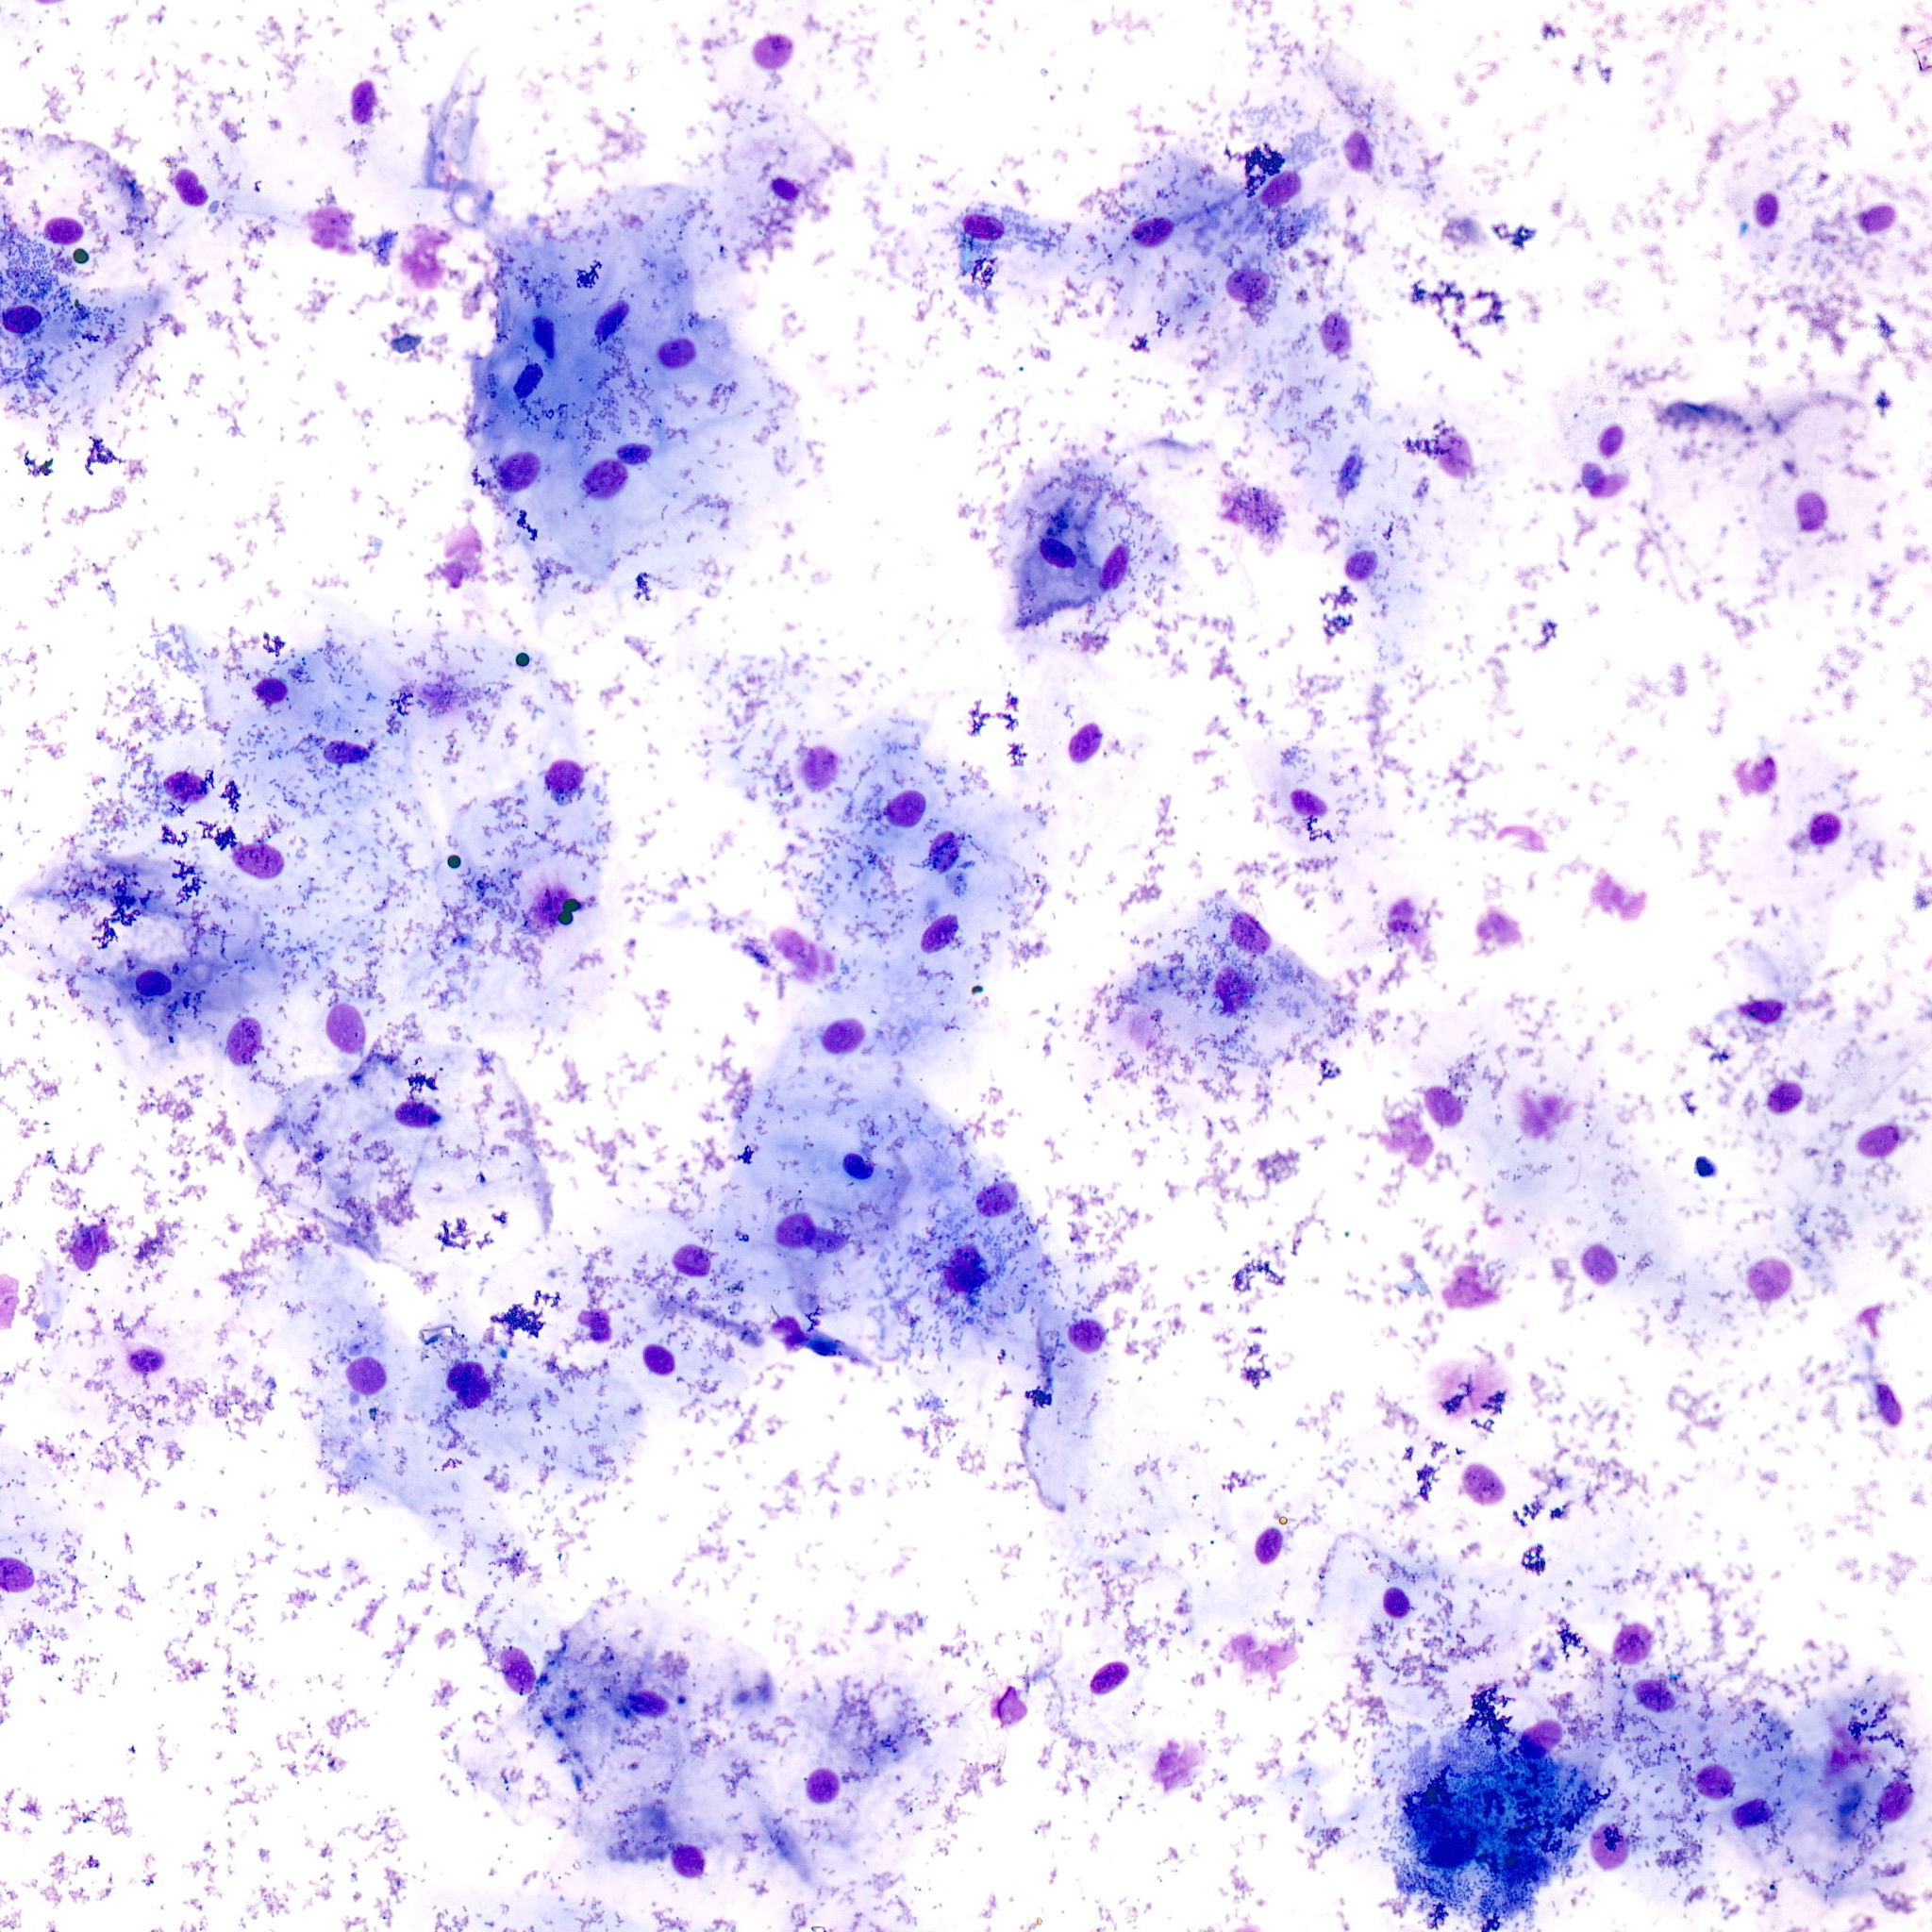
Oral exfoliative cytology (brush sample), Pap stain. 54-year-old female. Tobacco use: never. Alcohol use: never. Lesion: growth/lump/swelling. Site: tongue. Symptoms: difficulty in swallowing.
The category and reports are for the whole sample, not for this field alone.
Sample category II or III (scale I to IV): changes from mild to suspicious, short of a definite malignant diagnosis.
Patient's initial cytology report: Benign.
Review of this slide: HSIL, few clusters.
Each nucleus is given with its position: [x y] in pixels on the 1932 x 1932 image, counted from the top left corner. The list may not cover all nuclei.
Nuclei: [773 52]; [1358 150]; [191 188]; [785 189]; [1280 189]; [1766 209]; [1877 218]; [983 227]; [63 231]; [1152 232]; [1248 289]; [21 320]; [1335 334]; [676 353]; [1611 441]; [1454 457]; [518 471]; [1593 476]; [605 479]; [1610 485]; [1811 511]; [1361 565]; [1114 567]; [453 575]; [270 691]; [1084 743]; [346 752]; [818 768]; [565 782]; [185 788]; [1308 804]; [904 808]; [1824 829]; [944 851]; [258 860]; [940 933]; [1249 933]; [153 984]; [1233 991]; [345 1027]; [842 1036]; [244 1041]; [1785 1097]; [1444 1106]; [417 1114]; [1880 1141]; [996 1199]; [796 1230]; [85 1252]; [691 1260]; [1599 1264]; [1769 1281]; [1087 1335]; [659 1359]; [366 1376]; [1483 1484]; [1268 1545]; [17 1574]; [1397 1603]; [1633 1644]; [517 1672]; [1109 1678]; [1655 1695]; [647 1703]; [1541 1736]; [1715 1781]; [823 1785]; [1895 1802]; [1753 1813]; [1609 1846]; [688 1861]